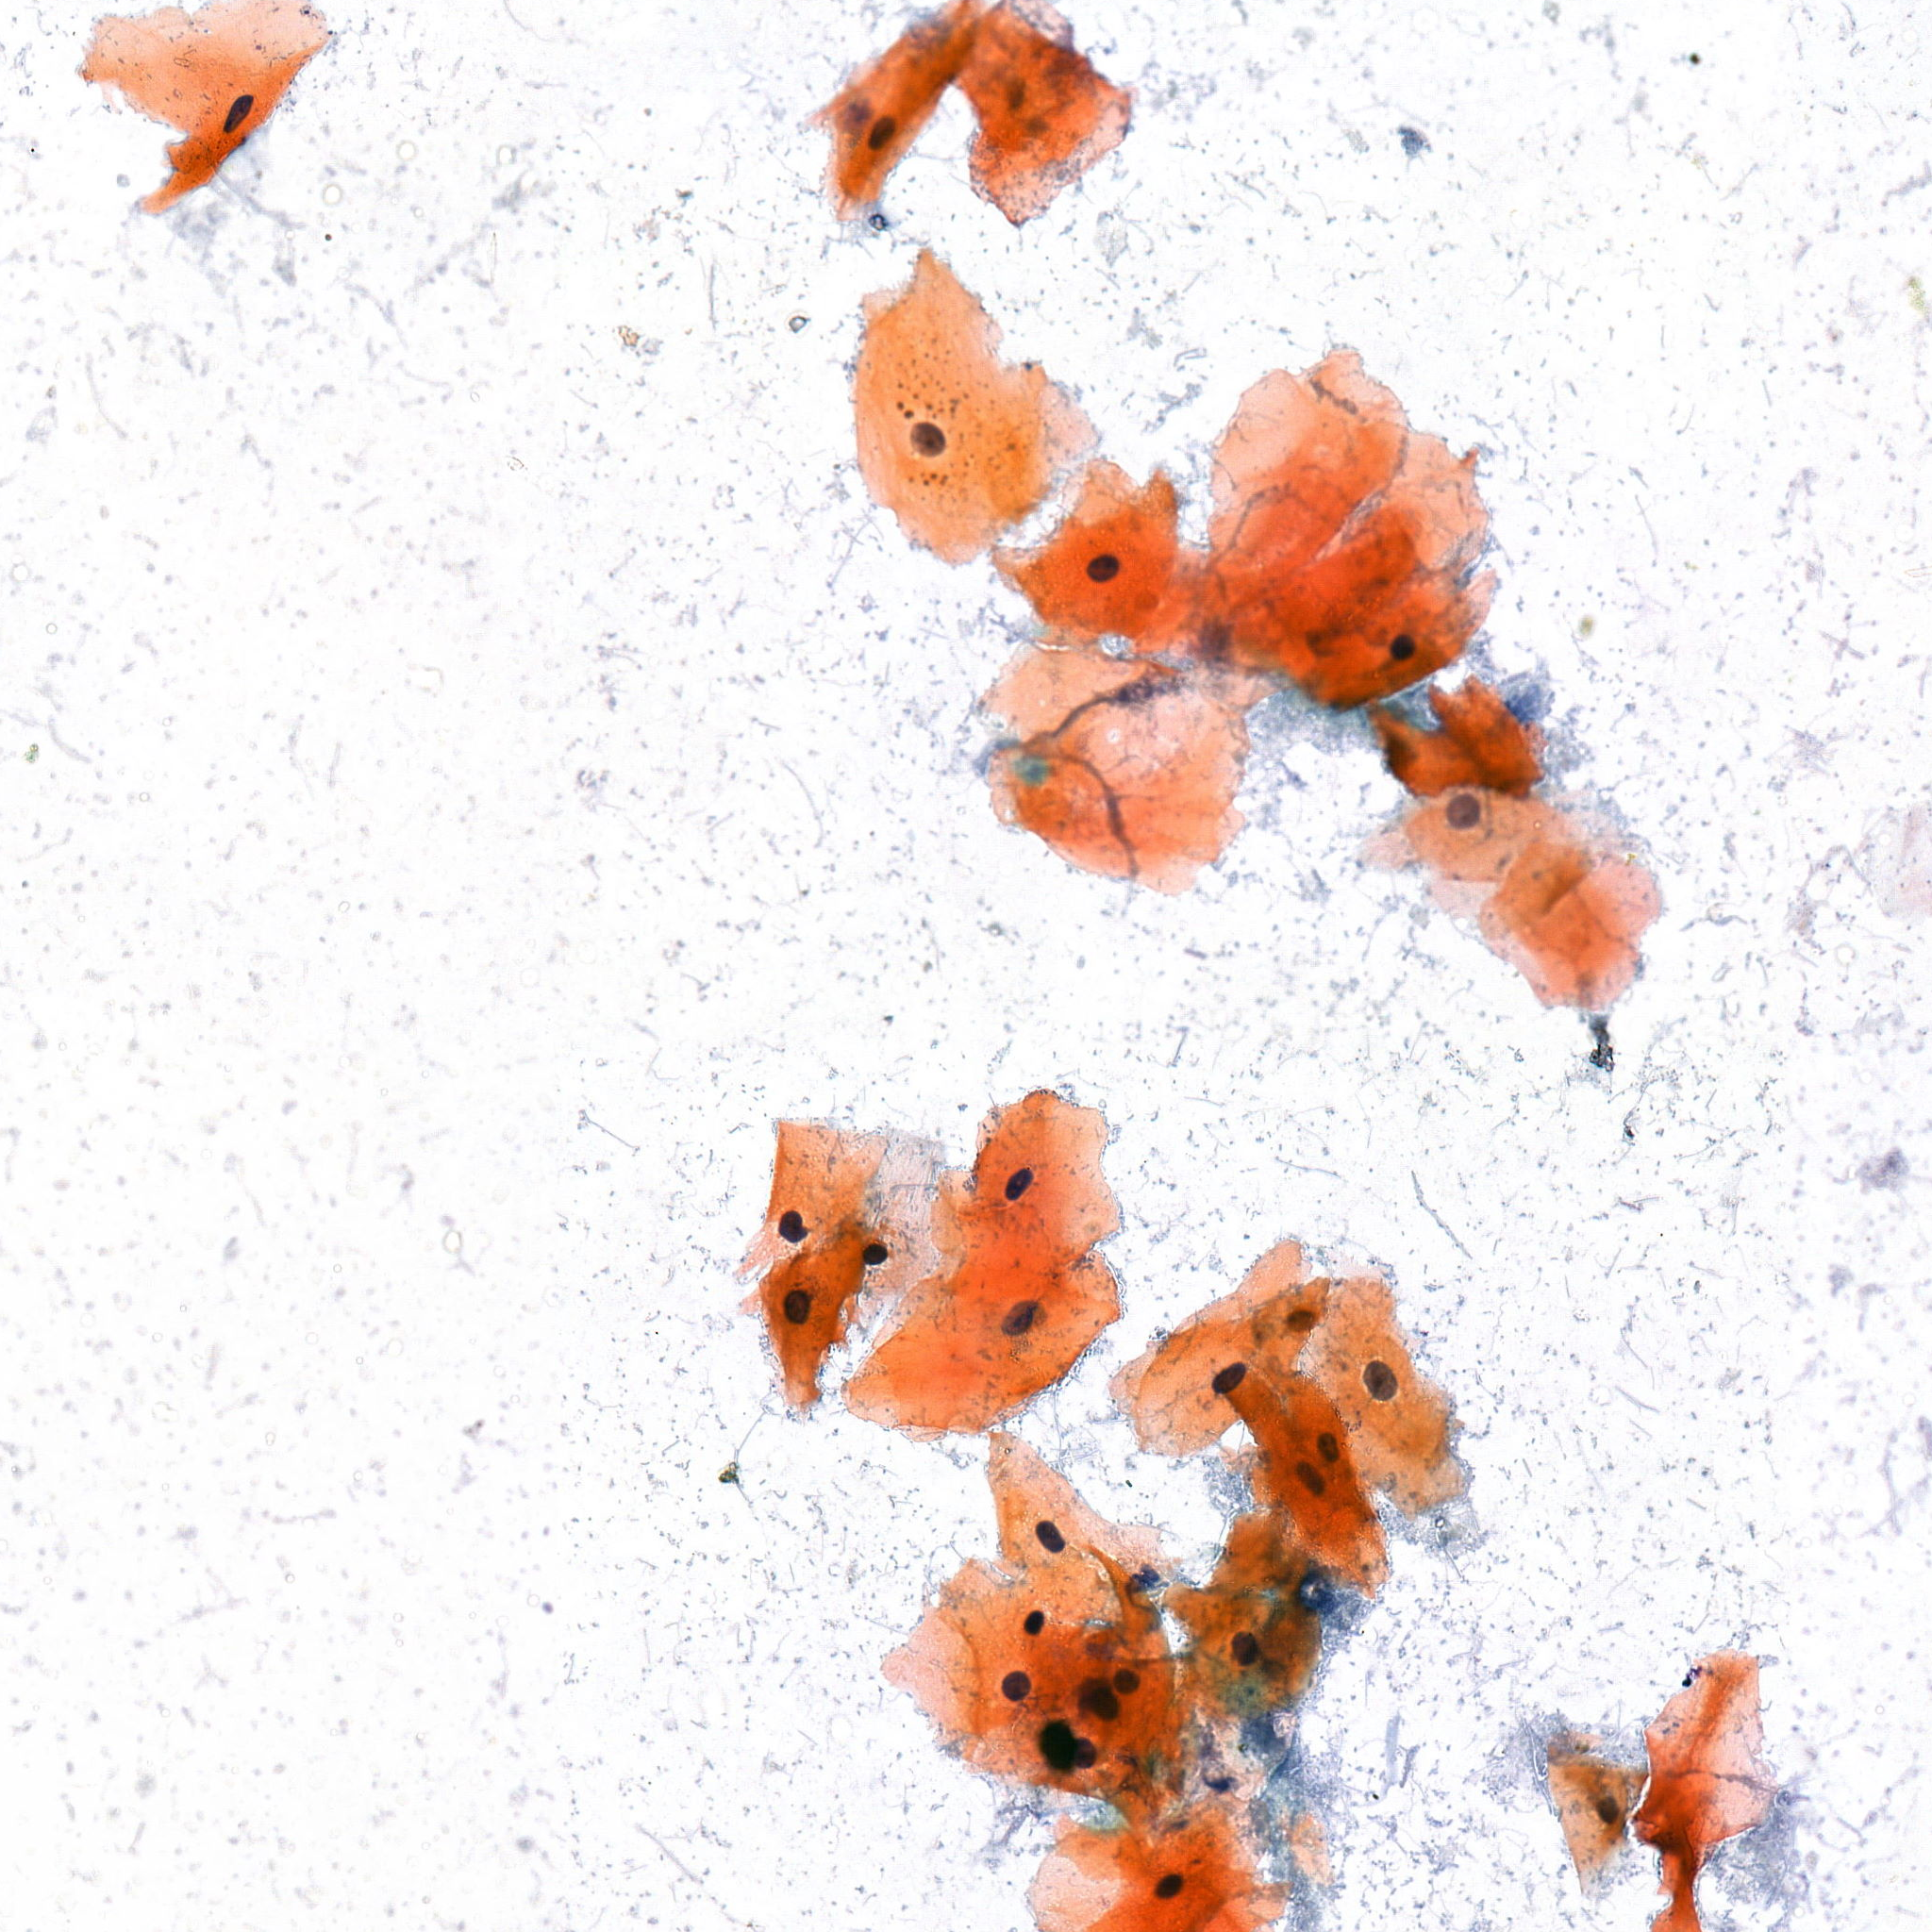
Cells brushed from the oral mucosa, Pap stain.
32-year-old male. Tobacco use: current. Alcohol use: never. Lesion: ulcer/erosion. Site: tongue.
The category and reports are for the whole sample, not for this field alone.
Cytological category of the sample: I of IV, normal or benign squamous epithelial cells, no cytological atypia.
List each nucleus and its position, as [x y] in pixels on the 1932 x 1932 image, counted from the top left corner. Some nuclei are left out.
Nuclei: [238 114]; [881 134]; [928 439]; [1104 568]; [1403 648]; [1464 813]; [1020 1185]; [792 1226]; [874 1254]; [797 1308]; [1020 1318]; [1301 1320]; [1229 1377]; [1382 1380]; [1328 1447]; [1310 1478]; [1051 1537]; [1034 1623]; [1245 1649]; [1016 1687]; [1099 1699]; [1058 1746]; [1608 1810]; [1169 1888]
Original report on the patient: Normal.
Later read of this slide: NILM.